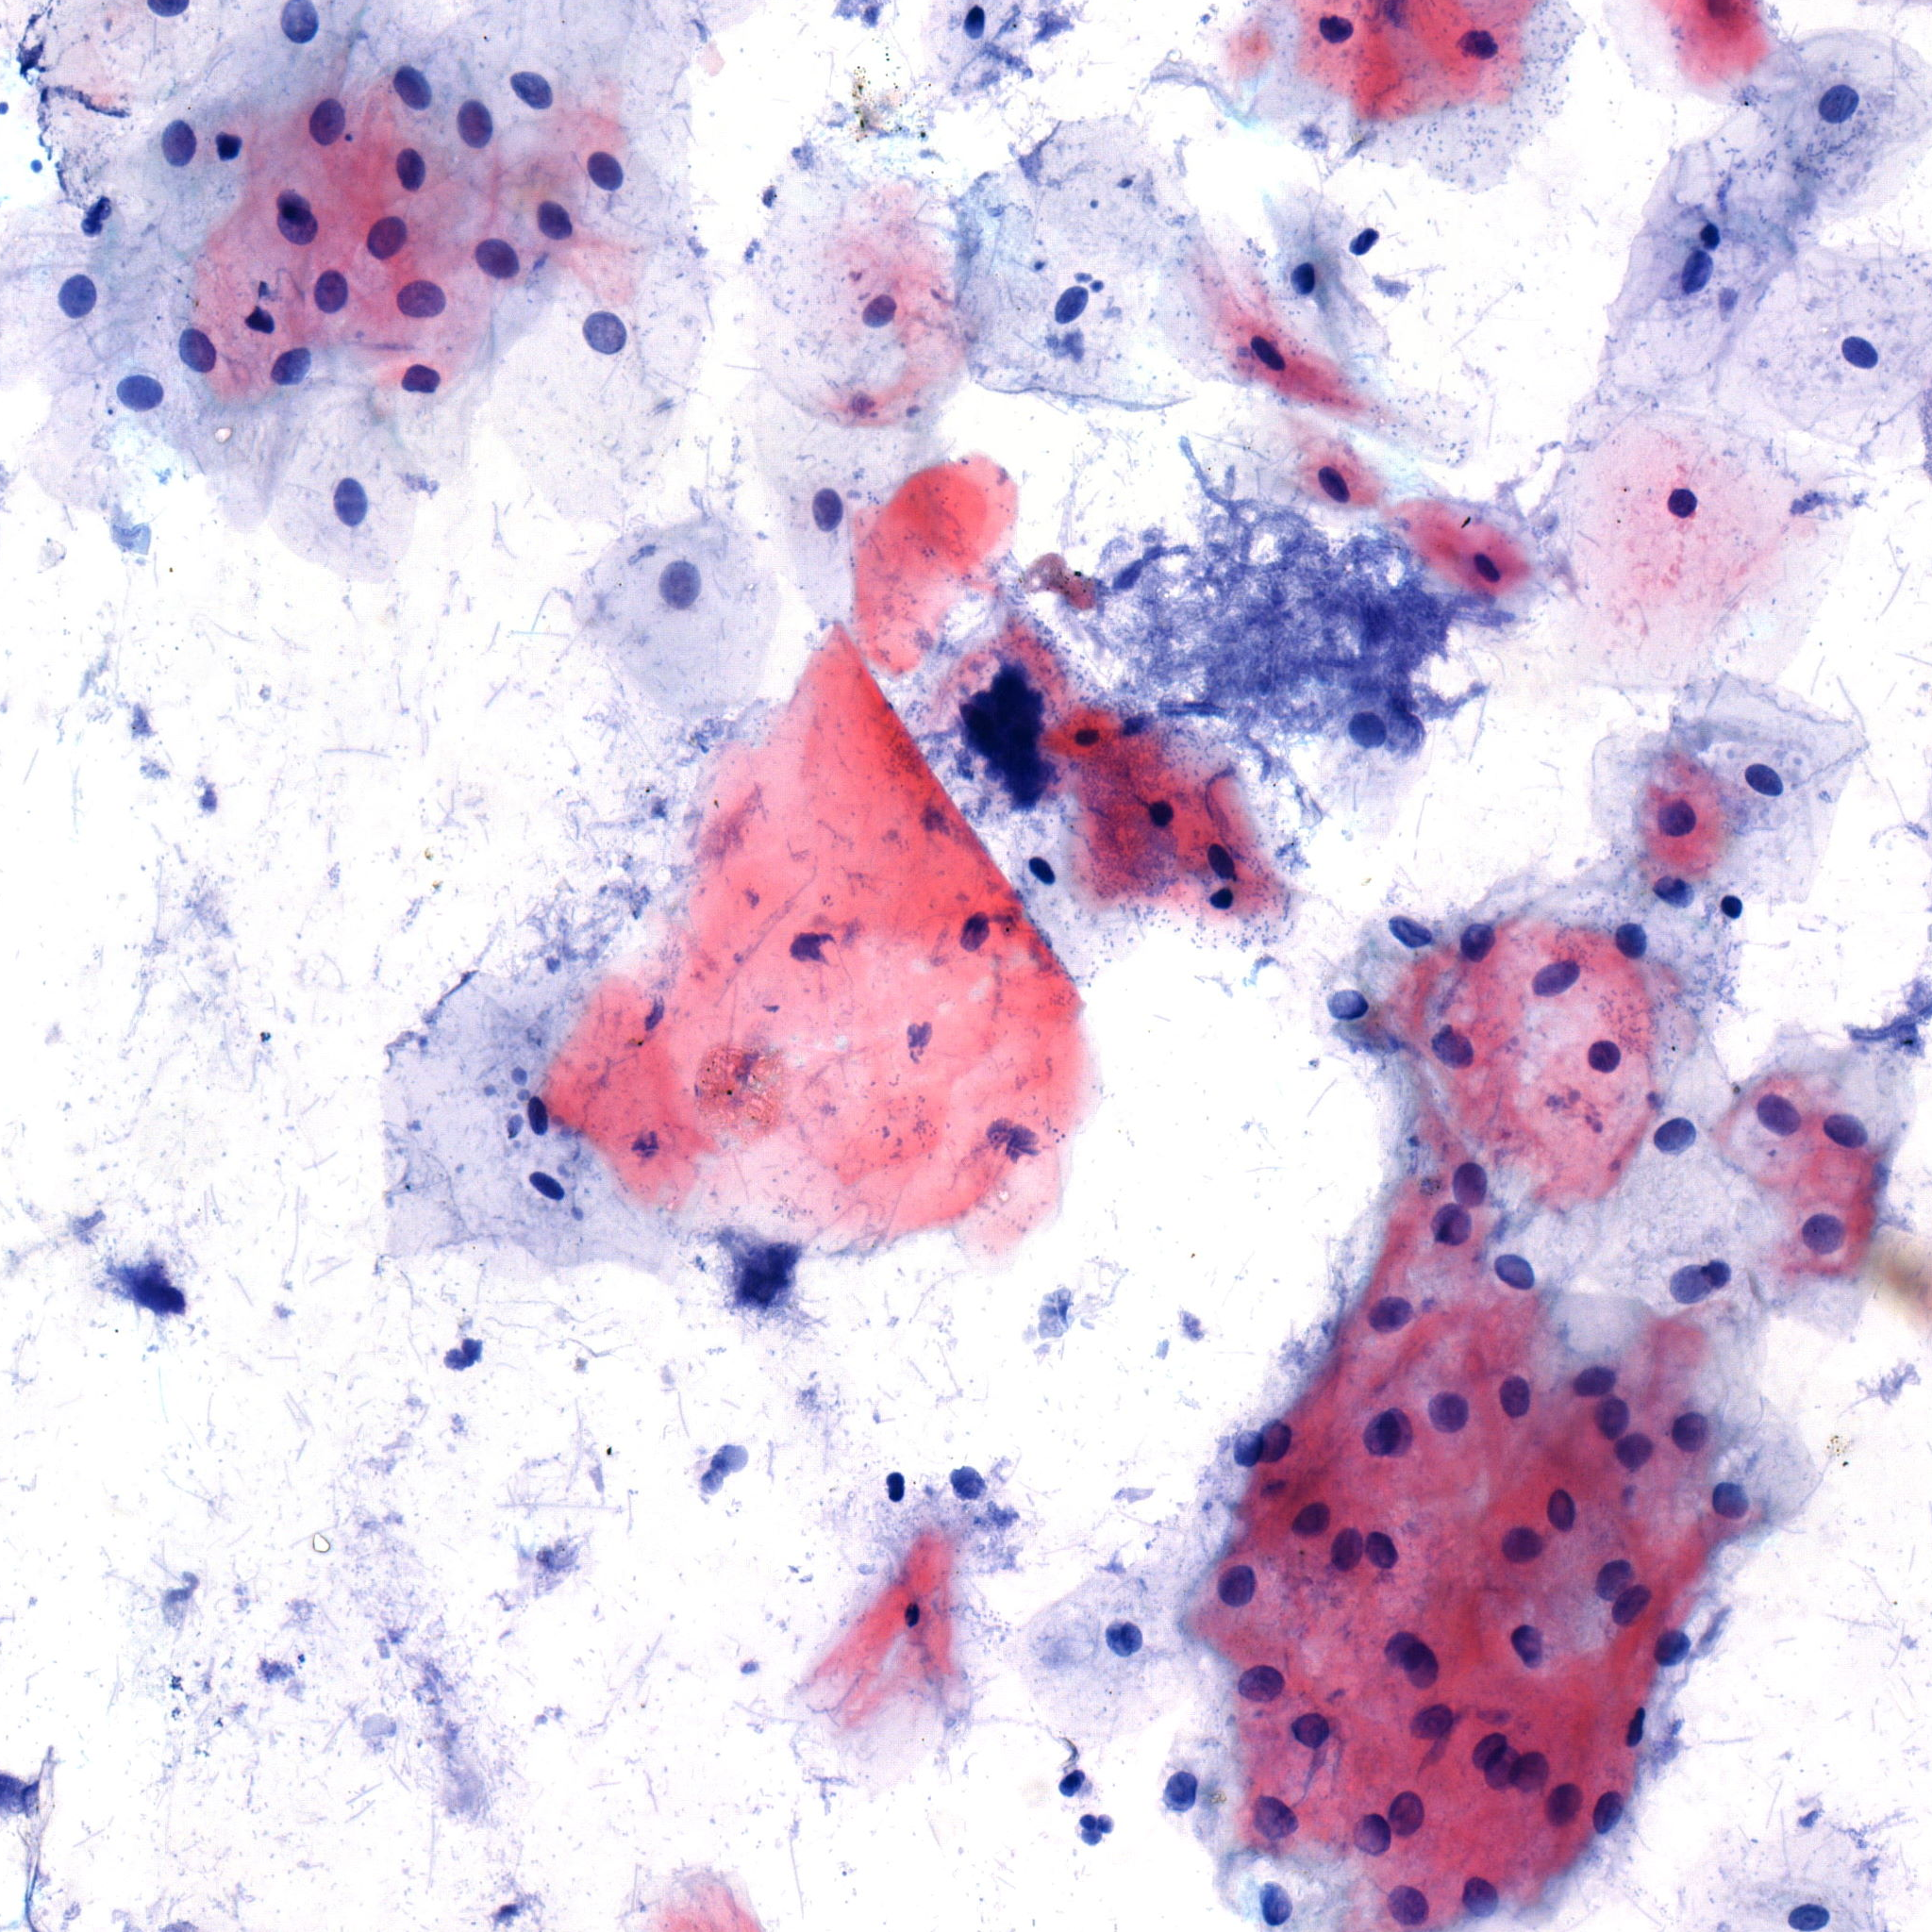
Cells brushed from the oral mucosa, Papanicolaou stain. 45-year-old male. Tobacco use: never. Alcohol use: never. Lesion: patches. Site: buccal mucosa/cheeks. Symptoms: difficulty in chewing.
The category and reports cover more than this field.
The sample was graded category I on a scale from I to IV: benign squamous cells without atypia.
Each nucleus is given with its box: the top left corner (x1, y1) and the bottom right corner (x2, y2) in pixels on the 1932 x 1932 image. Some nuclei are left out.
Nuclei: x1=280, y1=0, x2=318, y2=43; x1=1318, y1=15, x2=1353, y2=43; x1=1457, y1=28, x2=1498, y2=59; x1=392, y1=66, x2=431, y2=109; x1=509, y1=71, x2=552, y2=108; x1=1820, y1=85, x2=1858, y2=123; x1=308, y1=98, x2=345, y2=144; x1=457, y1=100, x2=492, y2=147; x1=160, y1=120, x2=196, y2=166; x1=215, y1=131, x2=241, y2=160; x1=395, y1=148, x2=425, y2=191; x1=586, y1=151, x2=624, y2=191; x1=276, y1=191, x2=317, y2=244; x1=537, y1=201, x2=573, y2=240; x1=366, y1=216, x2=407, y2=259; x1=474, y1=238, x2=519, y2=279; x1=1682, y1=250, x2=1713, y2=292; x1=313, y1=270, x2=348, y2=313; x1=58, y1=274, x2=97, y2=318; x1=396, y1=280, x2=445, y2=317; x1=1055, y1=285, x2=1088, y2=323; x1=861, y1=293, x2=896, y2=326; x1=244, y1=306, x2=275, y2=334; x1=178, y1=326, x2=216, y2=373; x1=1841, y1=337, x2=1878, y2=369; x1=1249, y1=335, x2=1286, y2=372; x1=270, y1=347, x2=311, y2=385; x1=400, y1=364, x2=441, y2=394; x1=115, y1=374, x2=163, y2=411; x1=1317, y1=465, x2=1350, y2=502; x1=332, y1=477, x2=368, y2=527; x1=1666, y1=488, x2=1698, y2=519; x1=810, y1=488, x2=844, y2=531; x1=1473, y1=553, x2=1502, y2=583; x1=658, y1=559, x2=701, y2=609; x1=1744, y1=762, x2=1784, y2=796; x1=1147, y1=800, x2=1174, y2=827; x1=1656, y1=797, x2=1697, y2=837; x1=959, y1=913, x2=990, y2=951; x1=1614, y1=923, x2=1646, y2=958; x1=1458, y1=923, x2=1495, y2=961; x1=790, y1=932, x2=832, y2=961; x1=1532, y1=959, x2=1579, y2=996; x1=1430, y1=1025, x2=1474, y2=1067; x1=1588, y1=1040, x2=1621, y2=1073; x1=1756, y1=1092, x2=1801, y2=1136; x1=1823, y1=1112, x2=1867, y2=1148; x1=1653, y1=1117, x2=1696, y2=1154; x1=1452, y1=1161, x2=1487, y2=1207; x1=1431, y1=1204, x2=1472, y2=1245; x1=1800, y1=1213, x2=1845, y2=1255; x1=1494, y1=1254, x2=1535, y2=1290; x1=1670, y1=1264, x2=1712, y2=1304; x1=1368, y1=1296, x2=1413, y2=1332; x1=1573, y1=1365, x2=1616, y2=1396; x1=1499, y1=1375, x2=1530, y2=1418; x1=1427, y1=1392, x2=1468, y2=1432; x1=1594, y1=1395, x2=1628, y2=1439; x1=1670, y1=1410, x2=1709, y2=1453; x1=1362, y1=1408, x2=1411, y2=1456; x1=1260, y1=1421, x2=1291, y2=1461; x1=1614, y1=1433, x2=1653, y2=1471; x1=1711, y1=1481, x2=1750, y2=1519; x1=1546, y1=1489, x2=1576, y2=1530; x1=1291, y1=1501, x2=1329, y2=1535; x1=1502, y1=1526, x2=1545, y2=1563; x1=1330, y1=1528, x2=1363, y2=1571; x1=1365, y1=1531, x2=1397, y2=1569; x1=1595, y1=1559, x2=1633, y2=1601; x1=1216, y1=1564, x2=1256, y2=1607; x1=1611, y1=1584, x2=1651, y2=1625; x1=904, y1=1603, x2=921, y2=1627; x1=1510, y1=1624, x2=1543, y2=1666; x1=1654, y1=1628, x2=1690, y2=1666; x1=1384, y1=1632, x2=1438, y2=1688; x1=1236, y1=1665, x2=1284, y2=1703; x1=1410, y1=1704, x2=1457, y2=1741; x1=1291, y1=1712, x2=1331, y2=1749; x1=1474, y1=1732, x2=1505, y2=1770; x1=1487, y1=1748, x2=1516, y2=1789; x1=1510, y1=1752, x2=1548, y2=1792; x1=1546, y1=1784, x2=1582, y2=1826; x1=1592, y1=1790, x2=1624, y2=1834; x1=1388, y1=1791, x2=1424, y2=1836; x1=1252, y1=1795, x2=1298, y2=1843; x1=1353, y1=1814, x2=1391, y2=1855; x1=1462, y1=1877, x2=1498, y2=1916; x1=1388, y1=1886, x2=1428, y2=1925; x1=1787, y1=1902, x2=1830, y2=1931
Original report on the patient: Normal.
Later read of this slide: NILM.